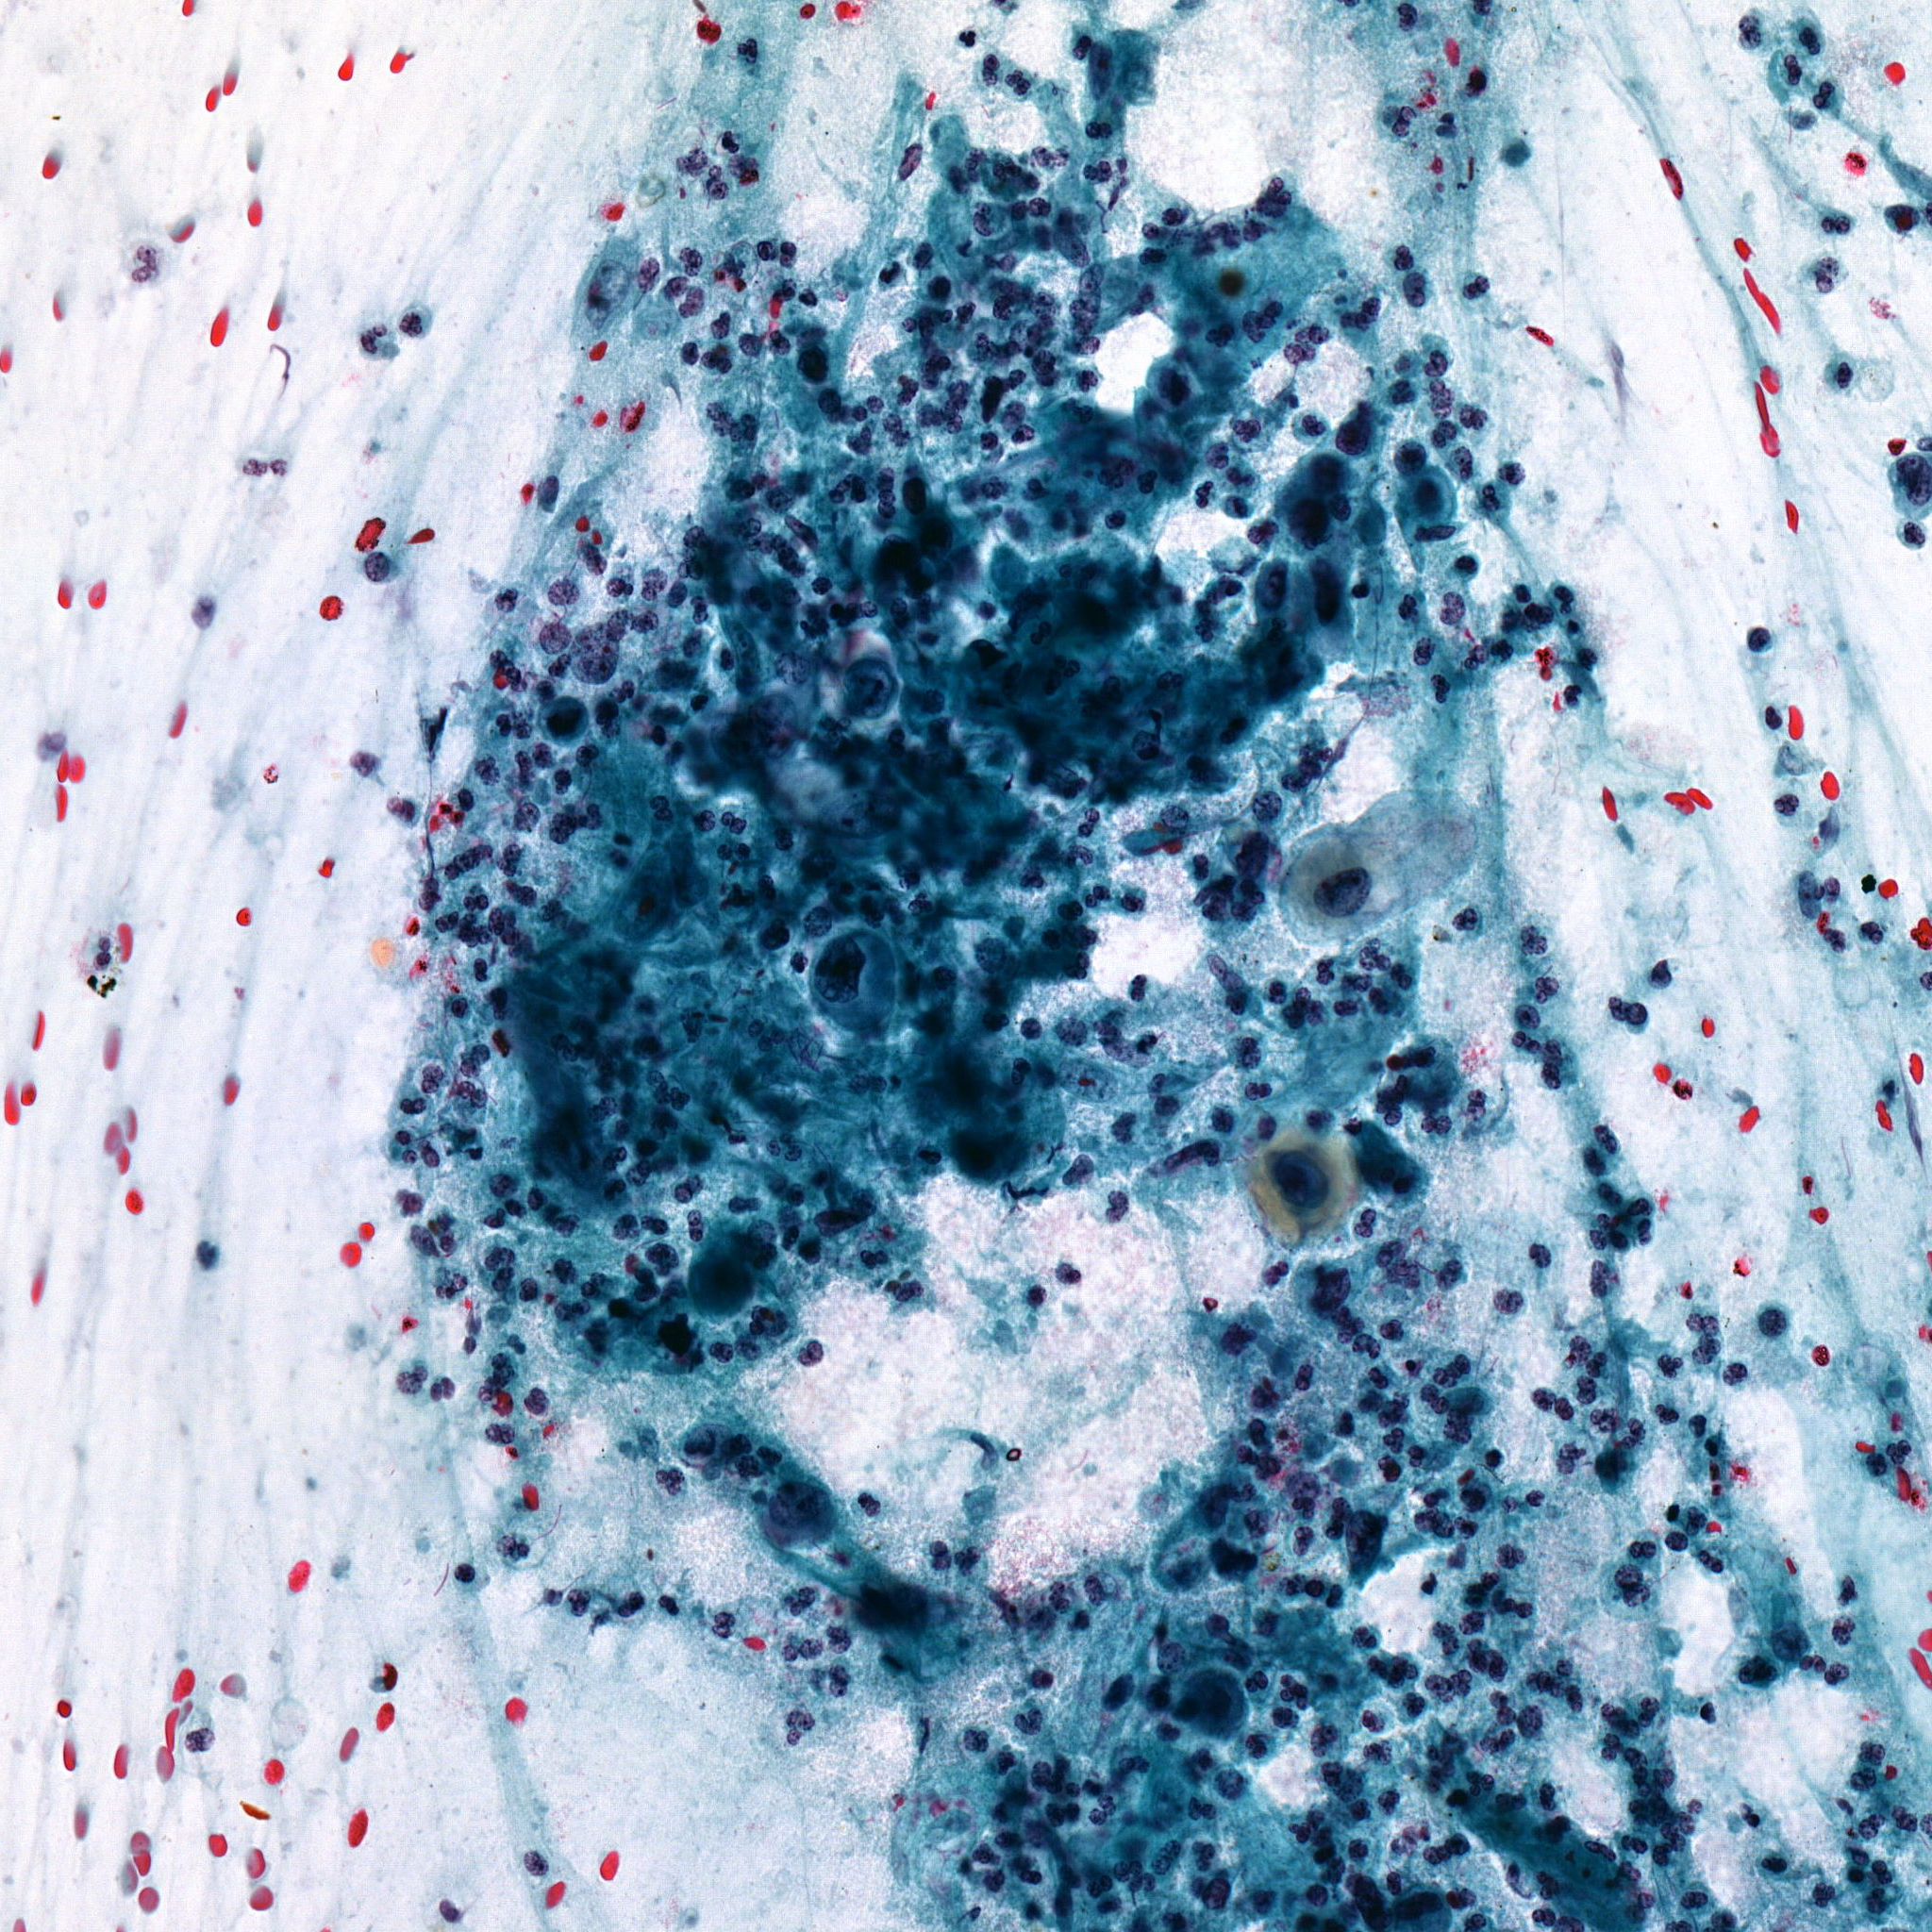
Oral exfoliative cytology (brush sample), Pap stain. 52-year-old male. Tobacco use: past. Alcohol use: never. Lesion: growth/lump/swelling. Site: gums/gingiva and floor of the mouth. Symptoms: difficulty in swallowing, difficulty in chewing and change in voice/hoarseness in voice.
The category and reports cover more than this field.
Cytological category of the sample: IV of IV, malignant cells.
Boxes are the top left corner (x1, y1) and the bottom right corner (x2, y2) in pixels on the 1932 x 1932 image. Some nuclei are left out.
Nuclei: x1=1314, y1=868, x2=1372, y2=918; x1=813, y1=939, x2=863, y2=1002; x1=1266, y1=1151, x2=1326, y2=1207
Original report on the patient: Squamous cell carcinoma.
Later read of this slide: Bizarre cells, multinucleation, notched nucleus, eosinophilic prominent nucleoli, tadpole cells are present; SCC.